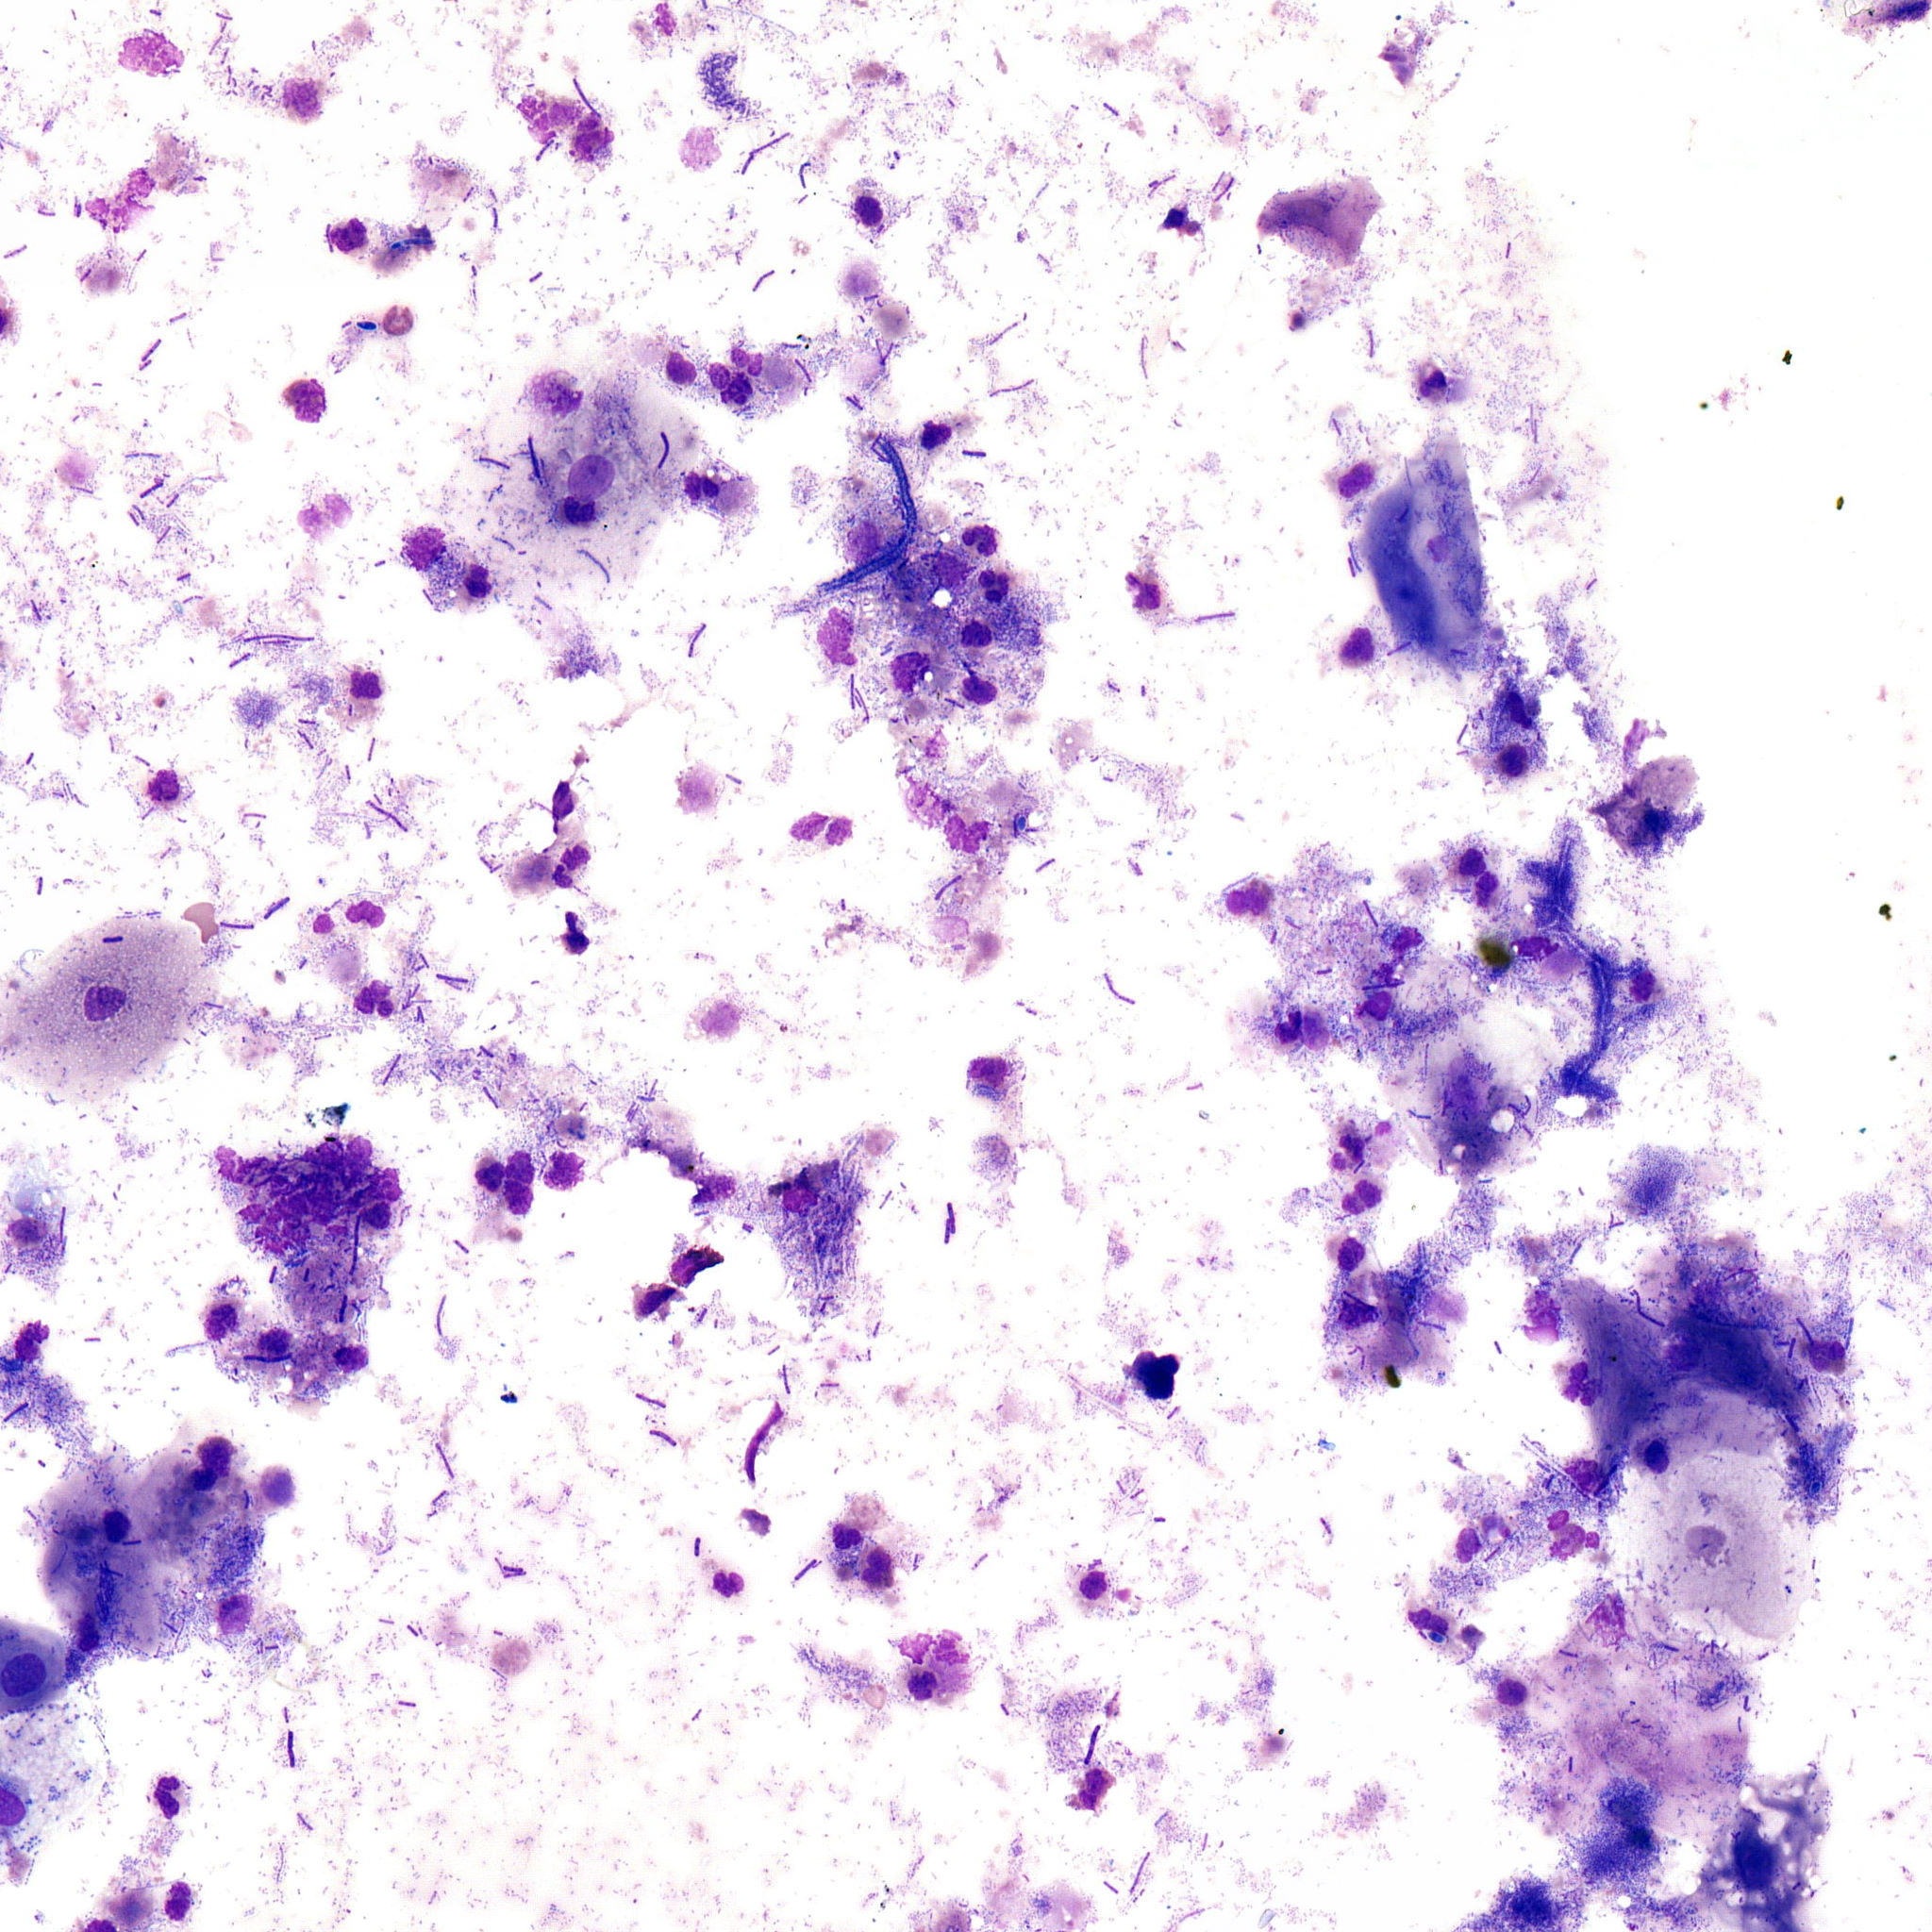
Cells brushed from the oral mucosa, MGG stain.
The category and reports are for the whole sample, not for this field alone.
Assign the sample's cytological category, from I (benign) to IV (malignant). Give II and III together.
Category II or III: changes from mild to suspicious, short of a definite malignant diagnosis.
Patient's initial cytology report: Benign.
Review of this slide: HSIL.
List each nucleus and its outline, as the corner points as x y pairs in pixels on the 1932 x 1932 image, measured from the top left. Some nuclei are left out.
Nucleus at [567 477 568 493 594 499 609 488 614 476 614 468 612 463 604 456 589 454 583 456 572 465]
Nucleus at [1426 543 1428 553 1436 562 1444 562 1449 558 1451 555 1451 540 1447 536 1437 534 1429 538]
Nucleus at [85 991 83 1009 86 1018 91 1021 103 1021 111 1018 125 1007 126 994 123 990 115 987 96 985 89 987]
Nucleus at [1336 1252 1336 1261 1339 1269 1344 1273 1349 1273 1357 1269 1362 1262 1366 1255 1366 1248 1357 1239 1345 1237 1339 1243]
Nucleus at [105 1517 108 1537 111 1541 121 1541 128 1531 128 1519 120 1512 110 1512]
Nucleus at [1 1672 1 1686 4 1693 8 1696 21 1697 29 1694 42 1684 45 1678 46 1664 36 1655 22 1654 8 1660]
Nucleus at [1495 1690 1497 1702 1505 1707 1521 1706 1524 1703 1528 1694 1526 1685 1513 1677 1502 1678 1497 1683]
Nucleus at [0 1787 0 1827 10 1828 20 1823 25 1815 25 1809 16 1794]
Nucleus at [163 1905 164 1912 169 1919 176 1922 182 1921 193 1904 194 1896 192 1890 185 1882 175 1881 167 1890]